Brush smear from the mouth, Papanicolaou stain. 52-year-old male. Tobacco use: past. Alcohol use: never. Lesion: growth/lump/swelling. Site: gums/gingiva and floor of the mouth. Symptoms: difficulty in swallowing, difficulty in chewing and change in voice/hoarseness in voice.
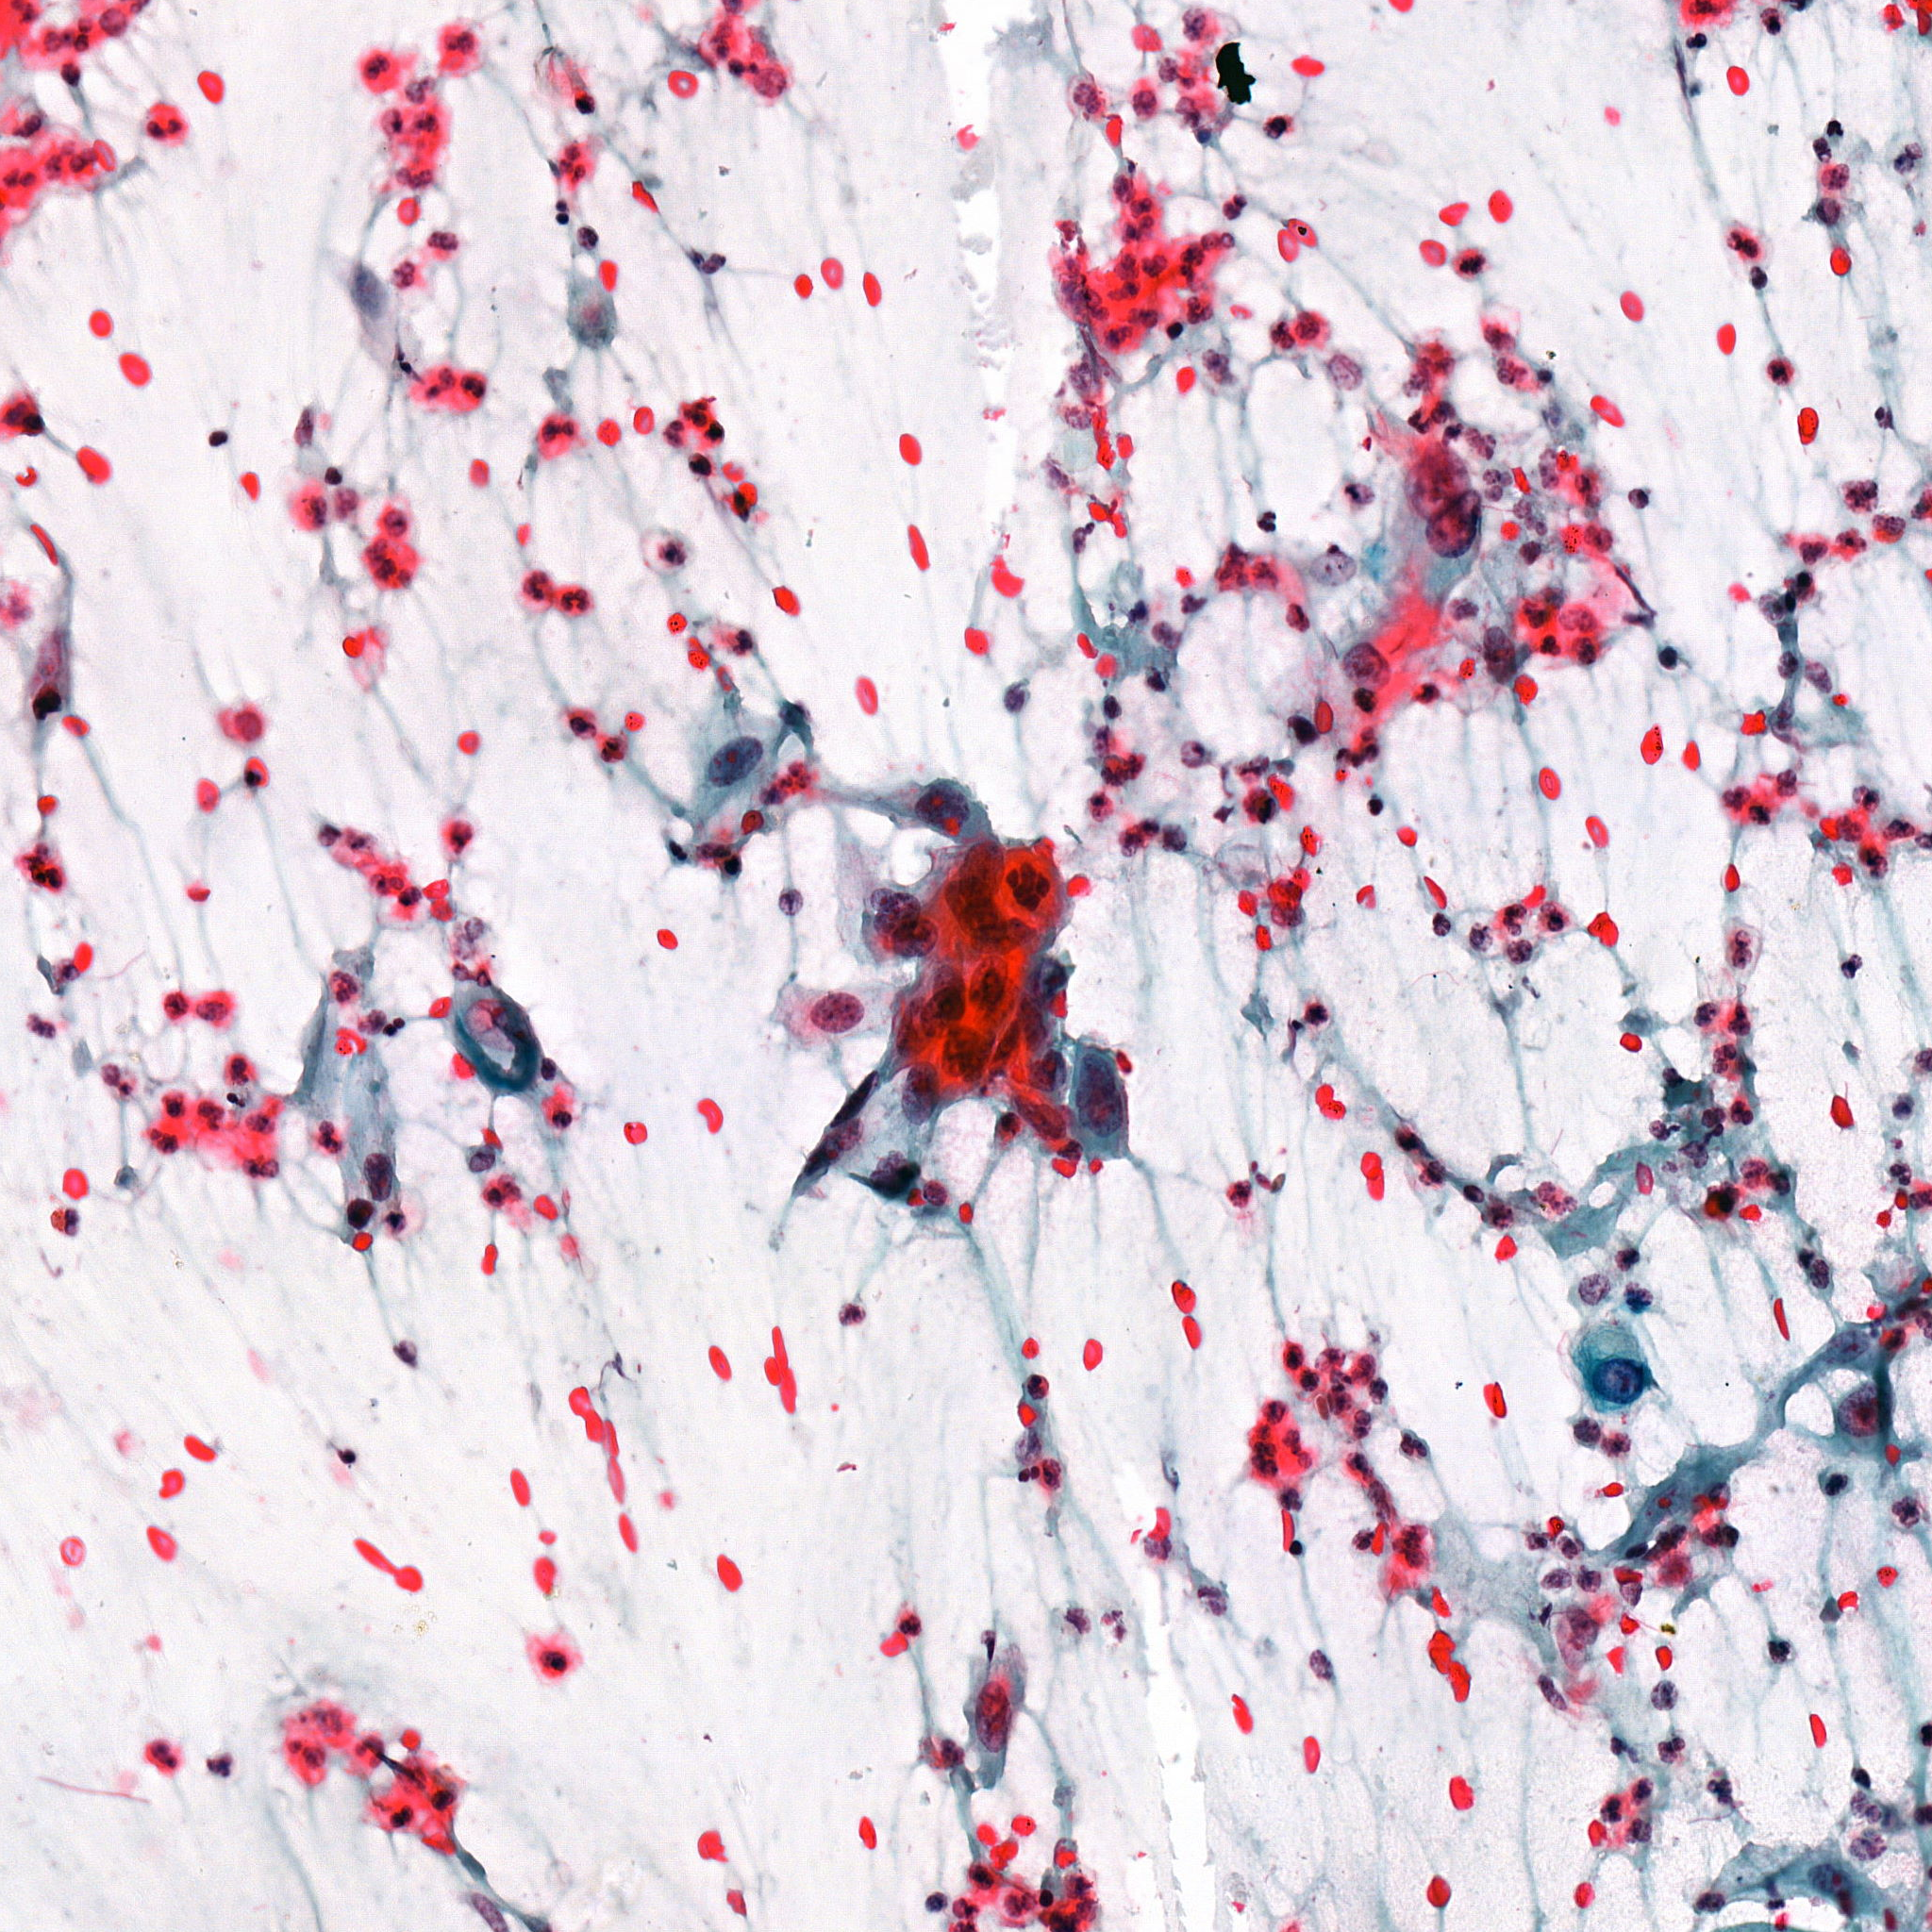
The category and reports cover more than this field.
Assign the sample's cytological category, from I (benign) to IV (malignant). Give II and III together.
Category IV: malignant cells with marked atypia.
First report, for the patient: Squamous cell carcinoma.
Second report, for this slide: Bizarre cells, multinucleation, notched nucleus, eosinophilic prominent nucleoli, tadpole cells are present; SCC.
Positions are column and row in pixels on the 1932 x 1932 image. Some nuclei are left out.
Nuclei: column 10, row 178; column 1435, row 483; column 1453, row 524; column 1334, row 566; column 1366, row 665; column 733, row 761; column 941, row 809; column 982, row 869; column 896, row 915; column 914, row 940; column 838, row 1013; column 918, row 1028; column 920, row 1093; column 1099, row 1095; column 378, row 1176; column 1849, row 1346; column 1867, row 1412; column 993, row 1717